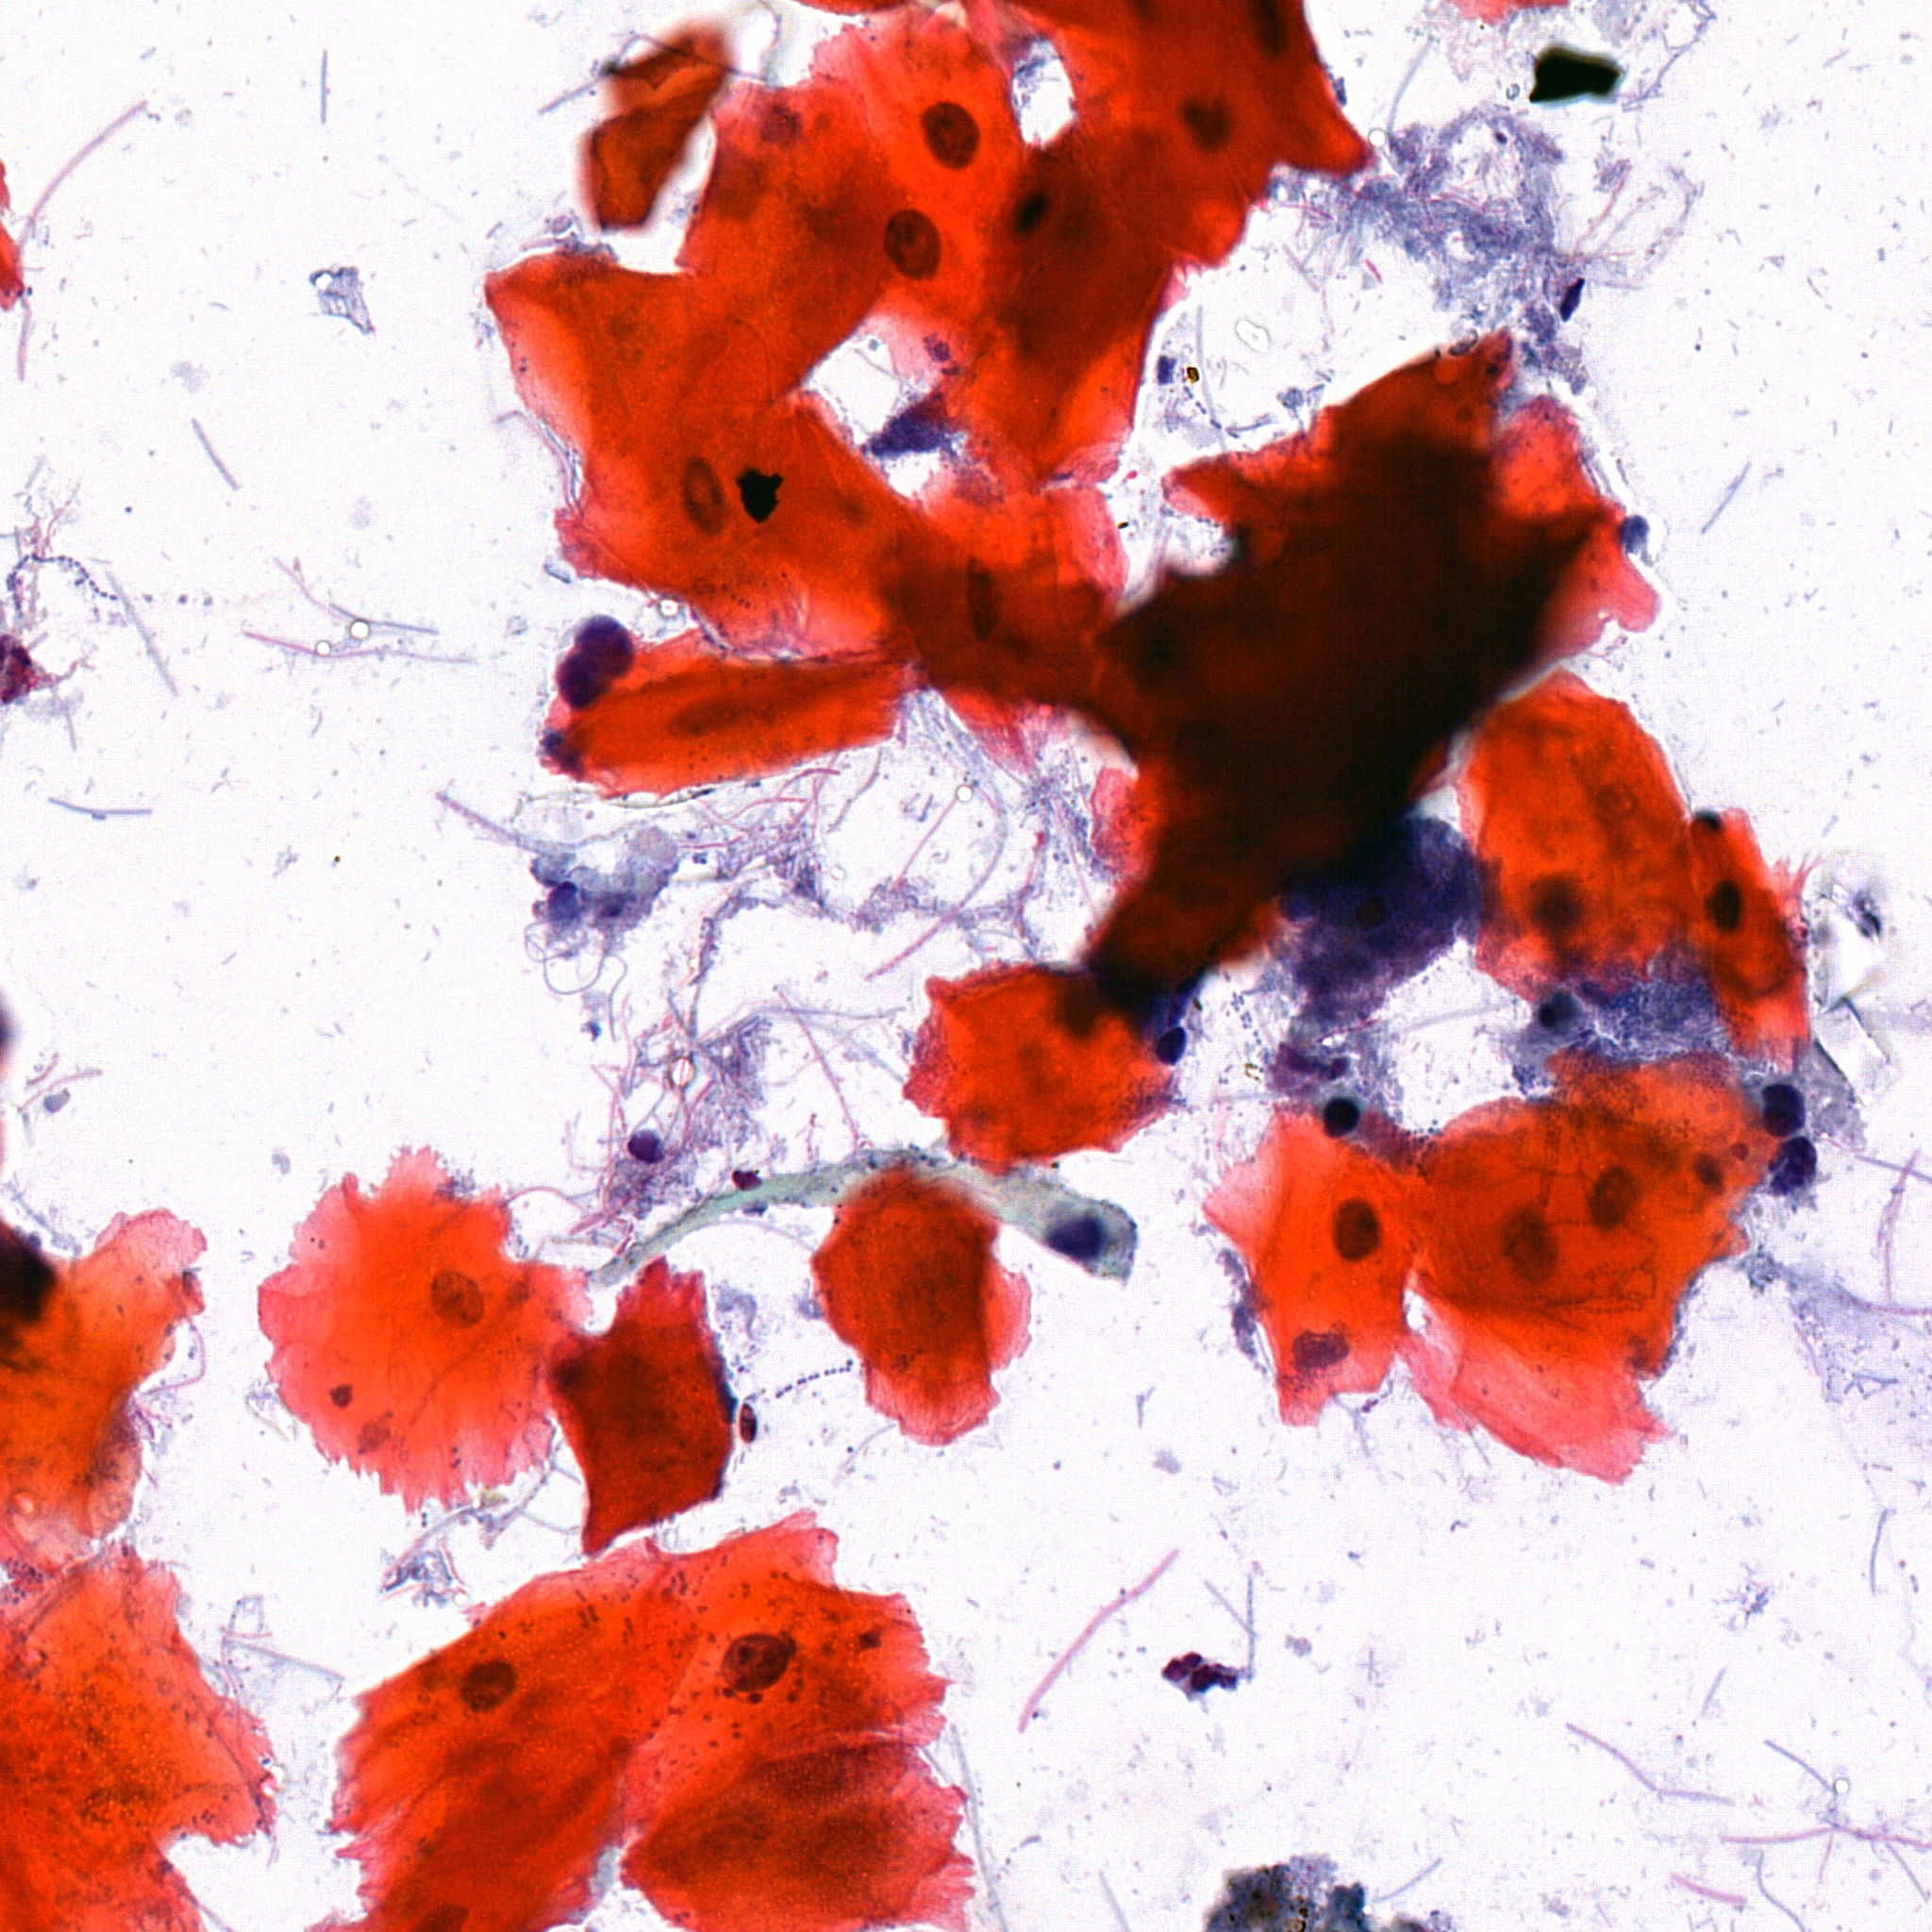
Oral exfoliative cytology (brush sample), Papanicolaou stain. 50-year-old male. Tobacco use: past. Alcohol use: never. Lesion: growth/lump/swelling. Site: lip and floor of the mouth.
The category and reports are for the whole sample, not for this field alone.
The sample was graded category II or III on a scale from I to IV: mild changes up to atypical or suspicious cells, not definitely malignant.
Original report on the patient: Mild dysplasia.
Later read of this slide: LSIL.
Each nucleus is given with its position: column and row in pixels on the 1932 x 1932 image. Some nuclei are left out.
Nuclei: column 950, row 133; column 912, row 244; column 705, row 497; column 1557, row 908; column 1618, row 1198; column 1357, row 1231; column 1528, row 1246; column 457, row 1299; column 1320, row 1352; column 757, row 1663; column 490, row 1685